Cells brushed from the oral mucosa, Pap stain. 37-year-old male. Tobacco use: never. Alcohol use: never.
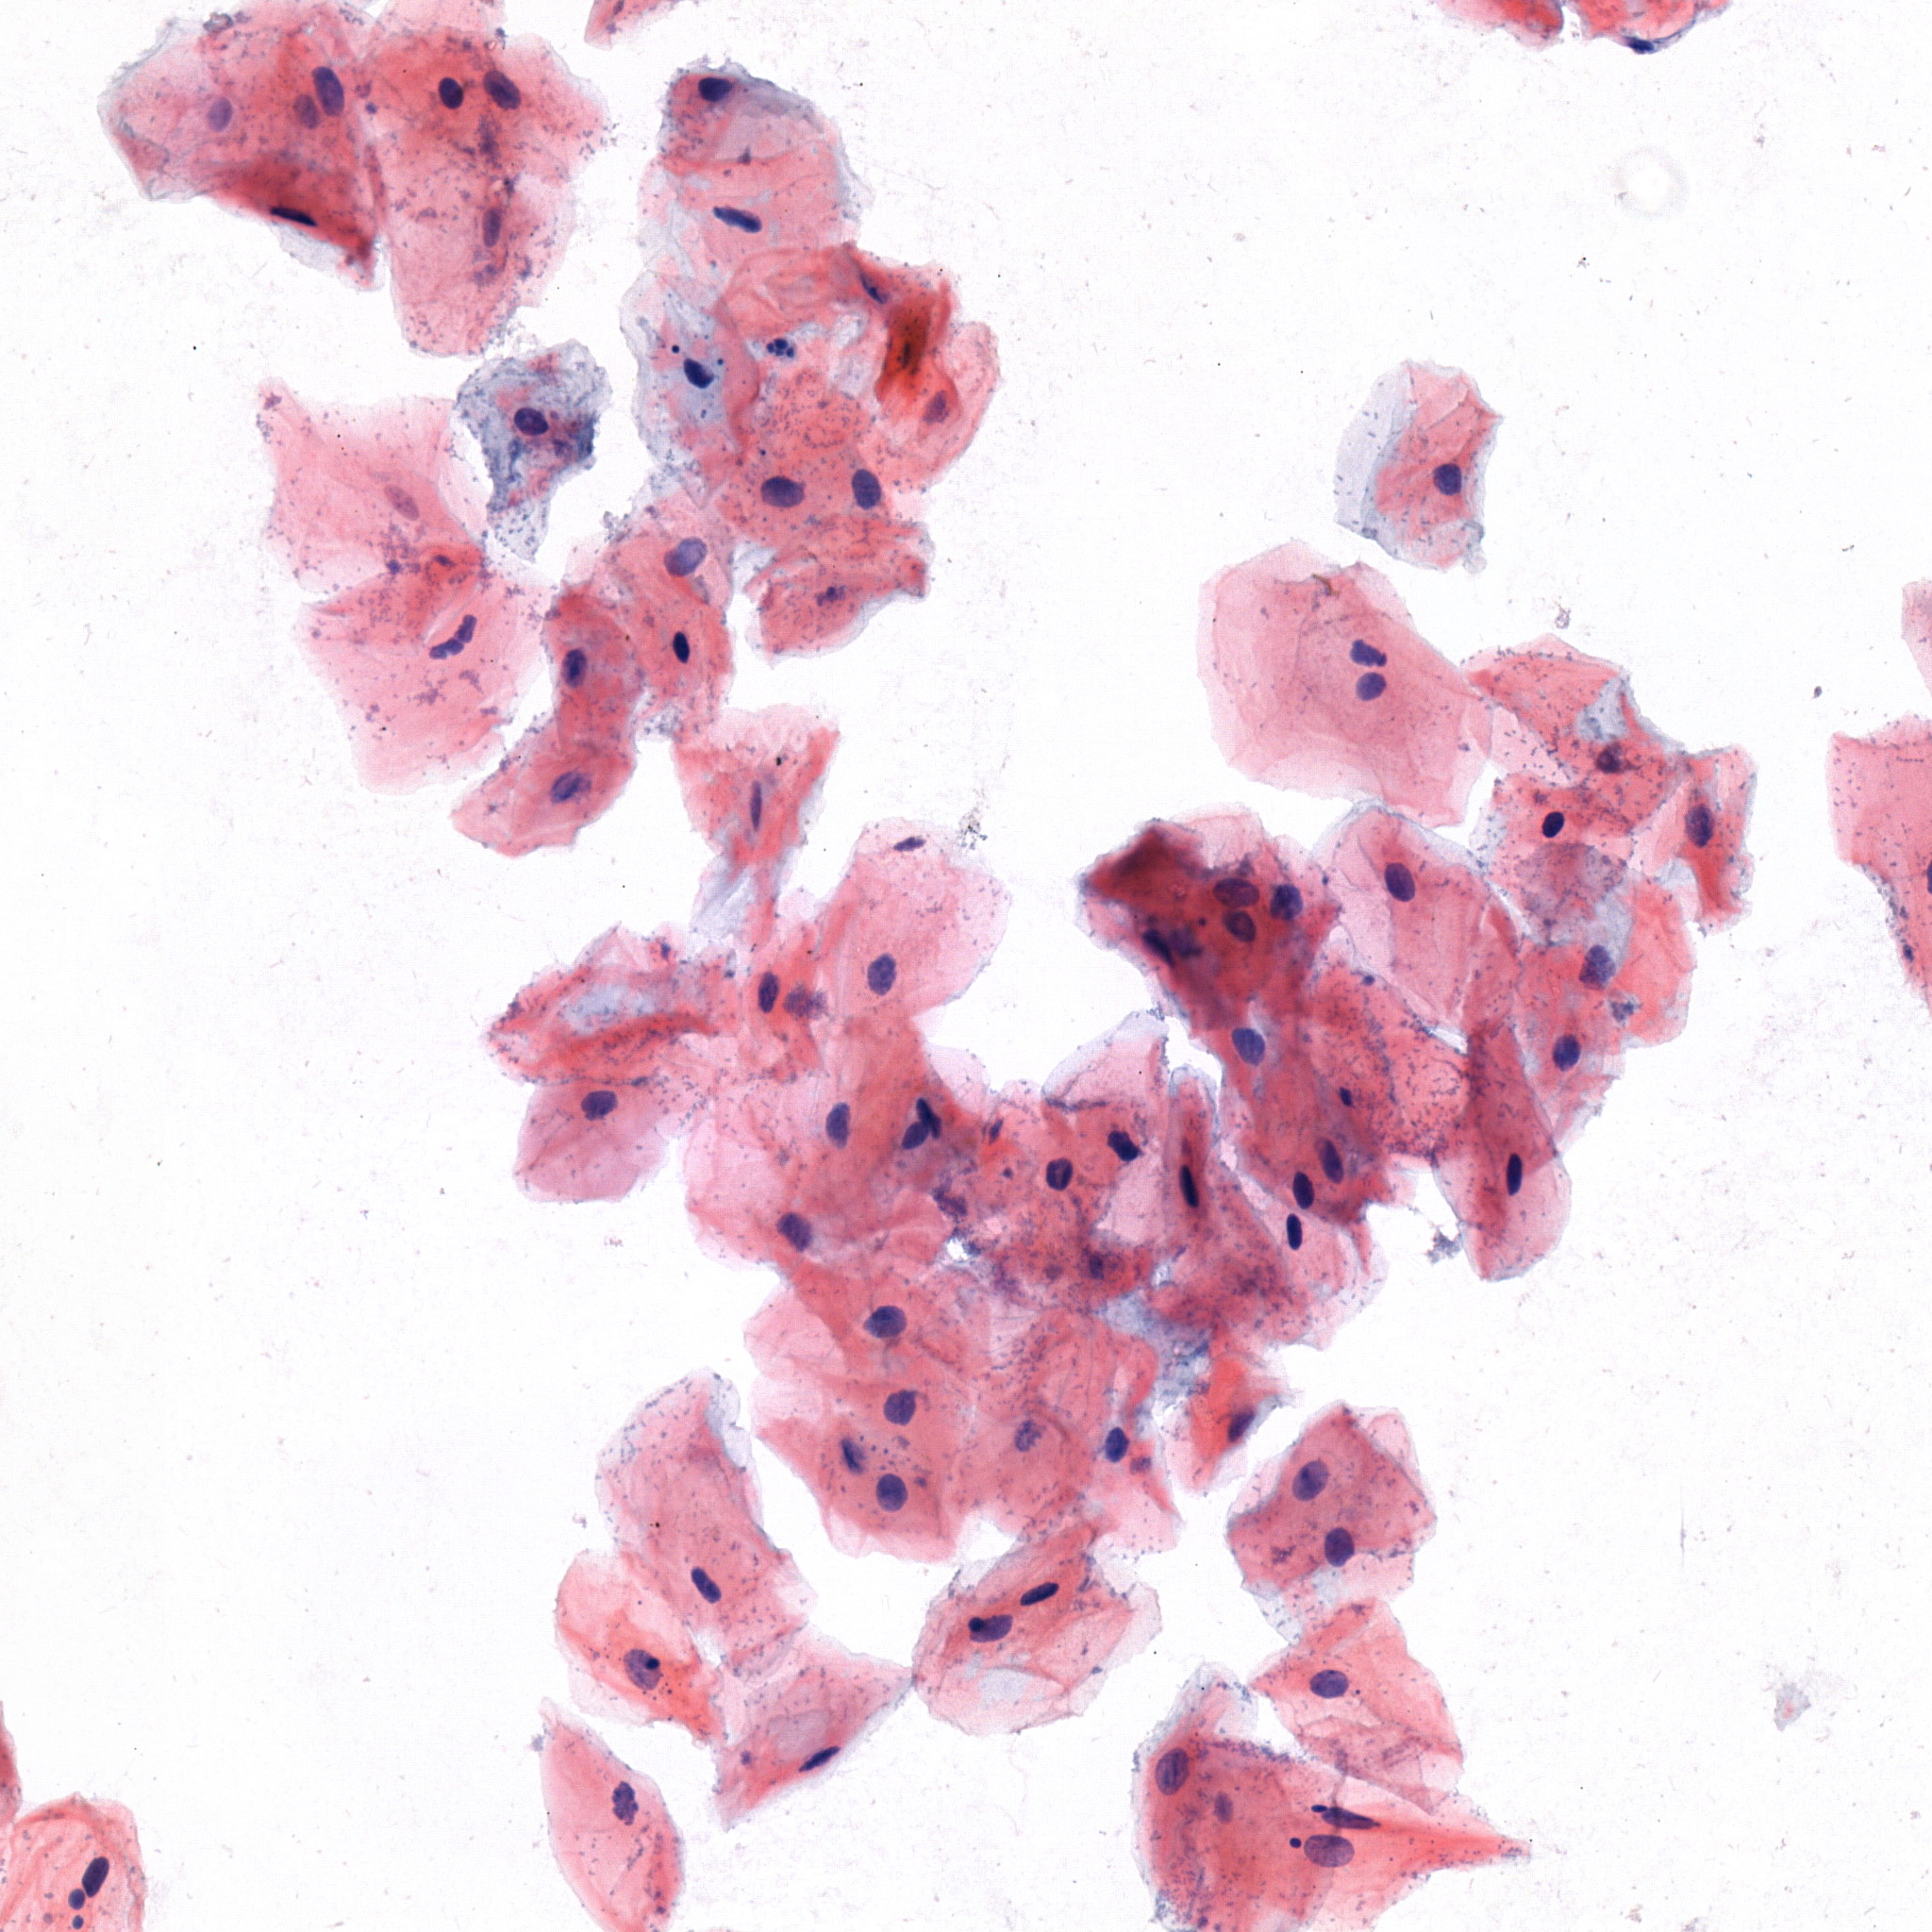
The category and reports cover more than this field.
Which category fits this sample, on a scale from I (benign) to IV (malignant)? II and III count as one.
Category I: benign squamous cells without atypia.
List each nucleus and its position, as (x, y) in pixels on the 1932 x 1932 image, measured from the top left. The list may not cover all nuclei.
Nuclei: (502, 89); (716, 89); (328, 91); (450, 92); (306, 111); (220, 114); (737, 219); (492, 228); (698, 373); (531, 422); (1448, 479); (867, 488); (782, 491); (685, 557); (681, 646); (1368, 653); (574, 667); (1370, 686); (570, 787); (1552, 824); (1700, 824); (1399, 882); (1236, 893); (1286, 902); (1240, 926); (1598, 967); (881, 974); (767, 992); (1248, 1046); (1566, 1052); (598, 1105); (837, 1124); (915, 1136); (1124, 1146); (1330, 1161); (1059, 1174); (1514, 1174); (1189, 1187); (1302, 1191); (794, 1231); (1294, 1232); (885, 1322); (900, 1407); (1116, 1445); (1310, 1480); (891, 1492); (1339, 1547); (706, 1584); (1039, 1593); (991, 1629); (641, 1669); (1329, 1684); (1171, 1771); (625, 1802); (1224, 1807); (1350, 1818); (1329, 1850); (95, 1876)
First report, for the patient: Superficial squamous epithelial cells in an amorphous background.
Second report, for this slide: NILM.